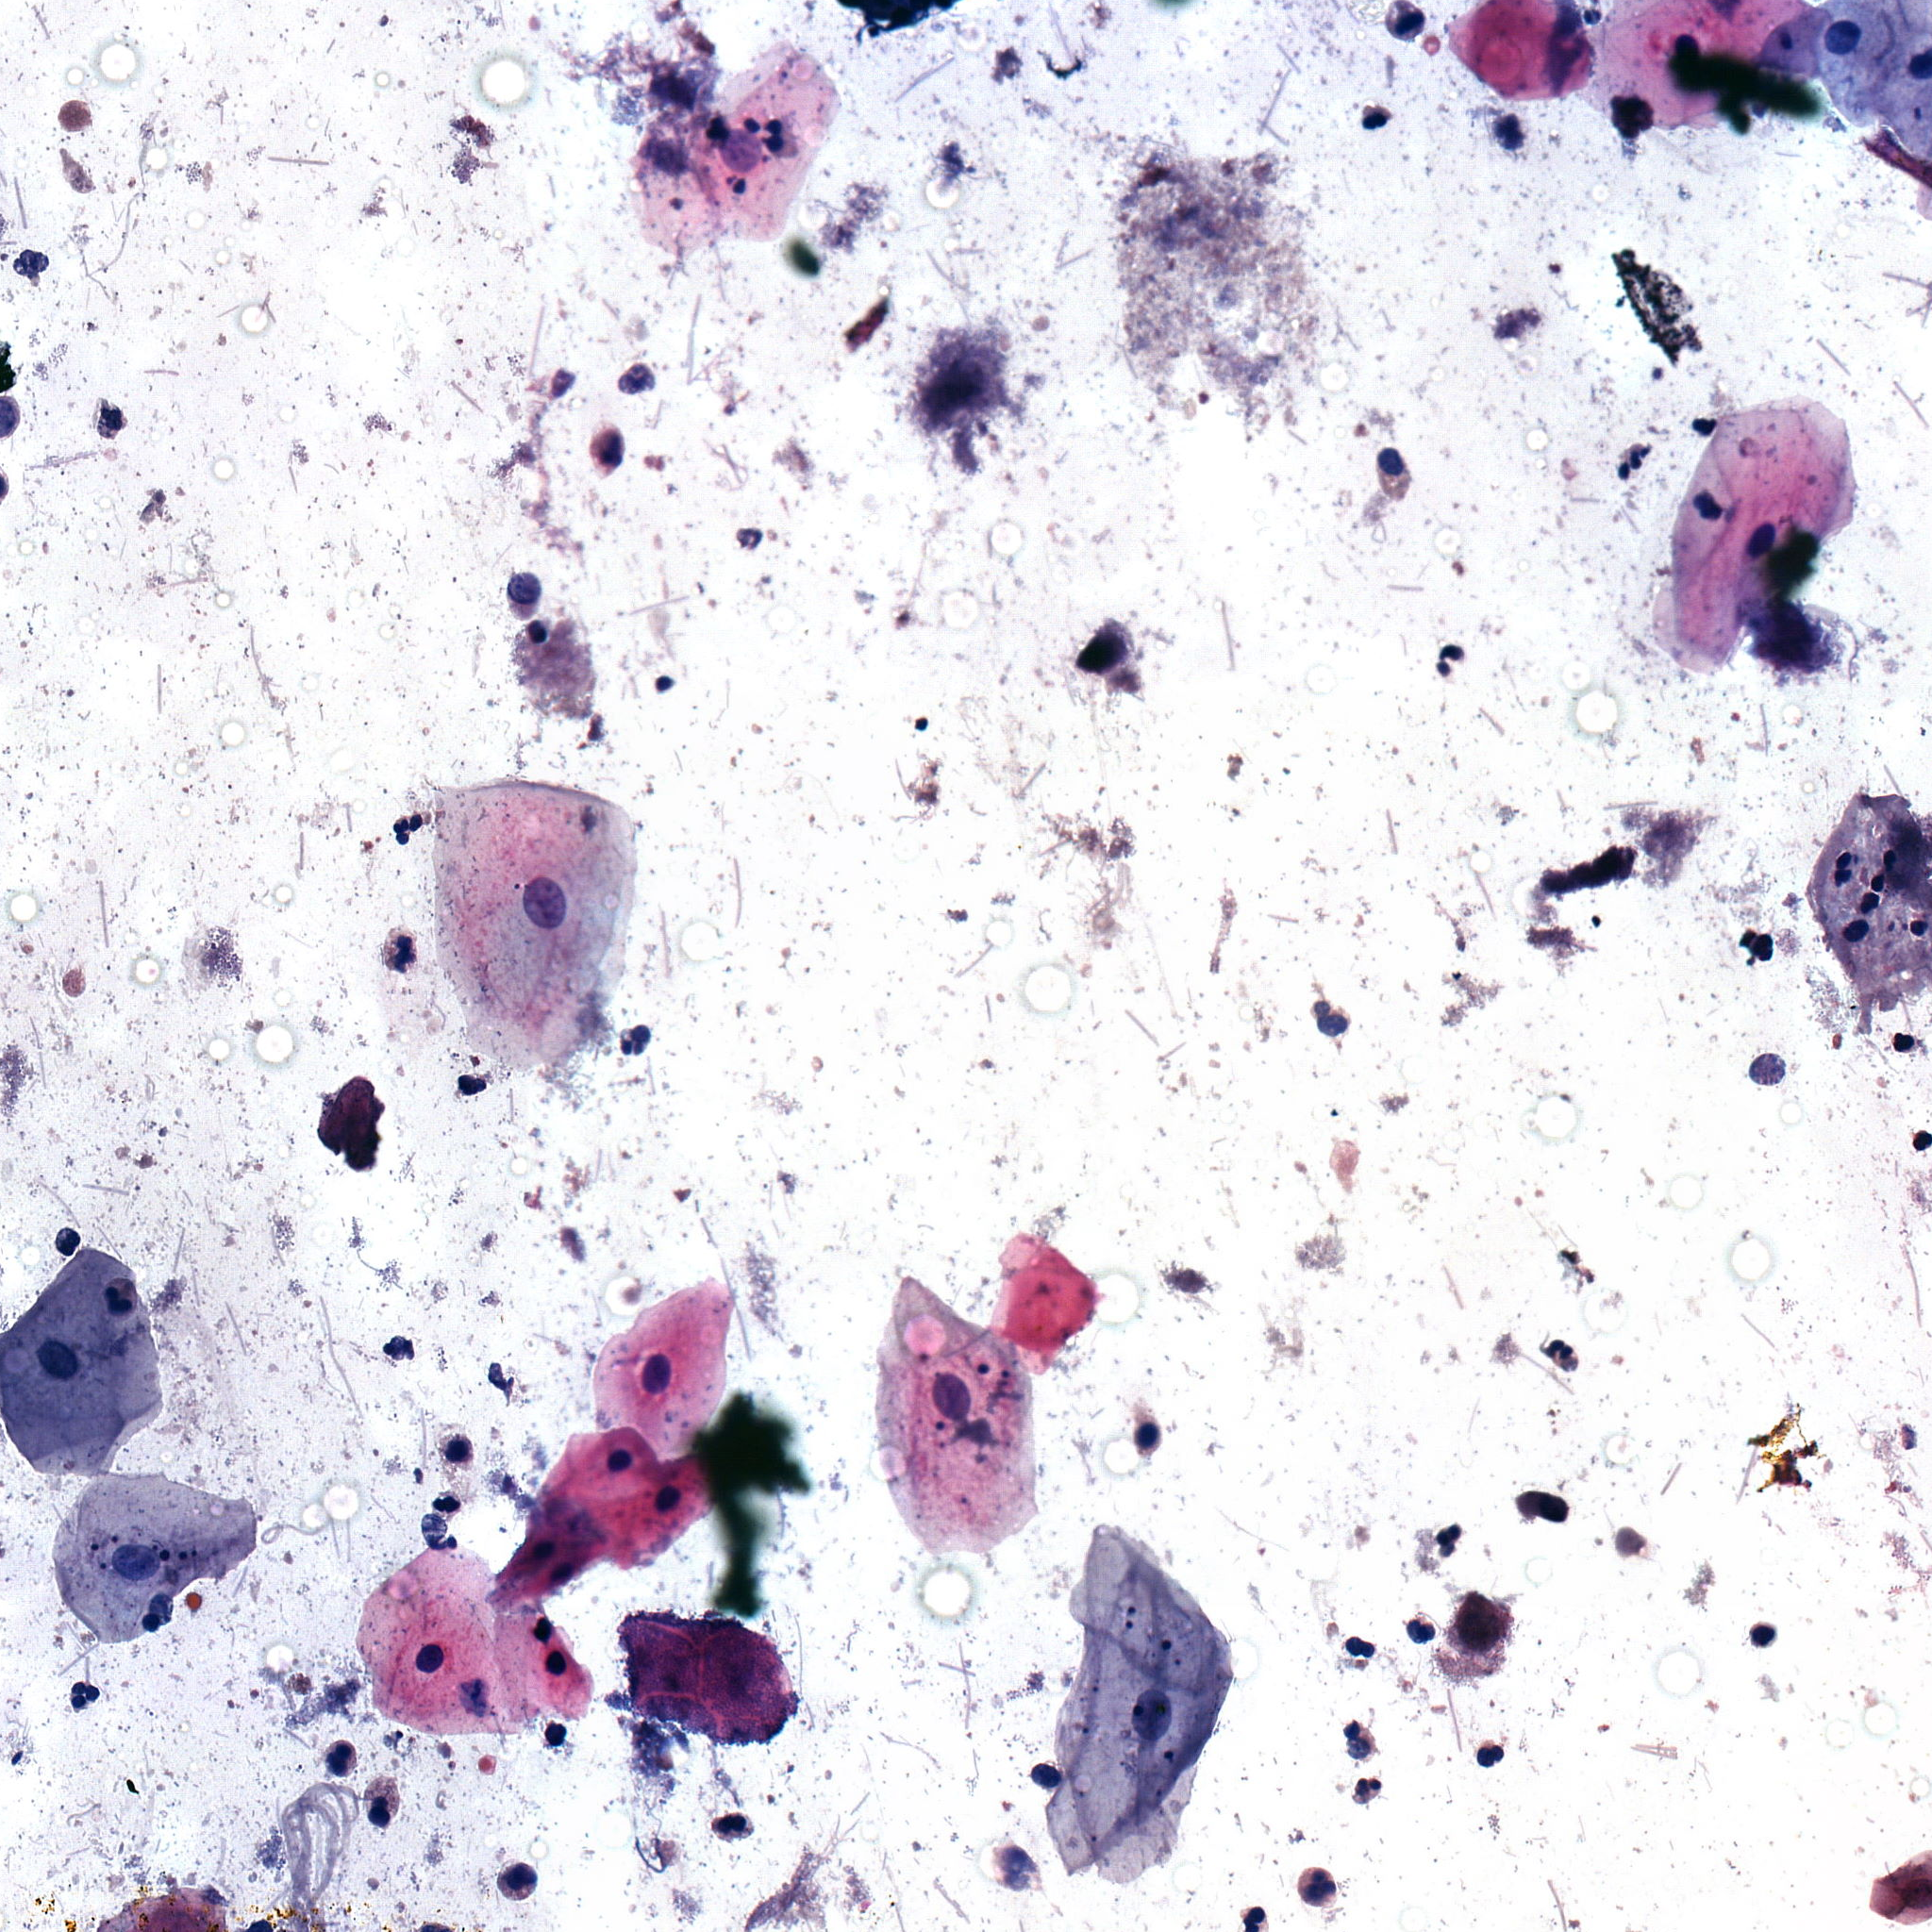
Oral brush cytology, Papanicolaou stain.
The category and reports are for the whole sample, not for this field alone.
Sample category I (scale I to IV): normal or benign squamous epithelial cells, no cytological atypia.
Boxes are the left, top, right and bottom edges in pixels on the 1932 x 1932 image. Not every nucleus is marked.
Nuclei: left=1826, top=21, right=1860, bottom=55; left=720, top=129, right=760, bottom=172; left=1748, top=524, right=1775, bottom=558; left=522, top=876, right=566, bottom=928; left=37, top=1341, right=77, bottom=1378; left=642, top=1354, right=671, bottom=1394; left=935, top=1374, right=971, bottom=1419; left=608, top=1450, right=630, bottom=1473; left=652, top=1486, right=682, bottom=1512; left=110, top=1545, right=158, bottom=1579; left=417, top=1644, right=443, bottom=1673; left=1134, top=1690, right=1172, bottom=1740
Original report on the patient: Normal.
Later read of this slide: NILM.